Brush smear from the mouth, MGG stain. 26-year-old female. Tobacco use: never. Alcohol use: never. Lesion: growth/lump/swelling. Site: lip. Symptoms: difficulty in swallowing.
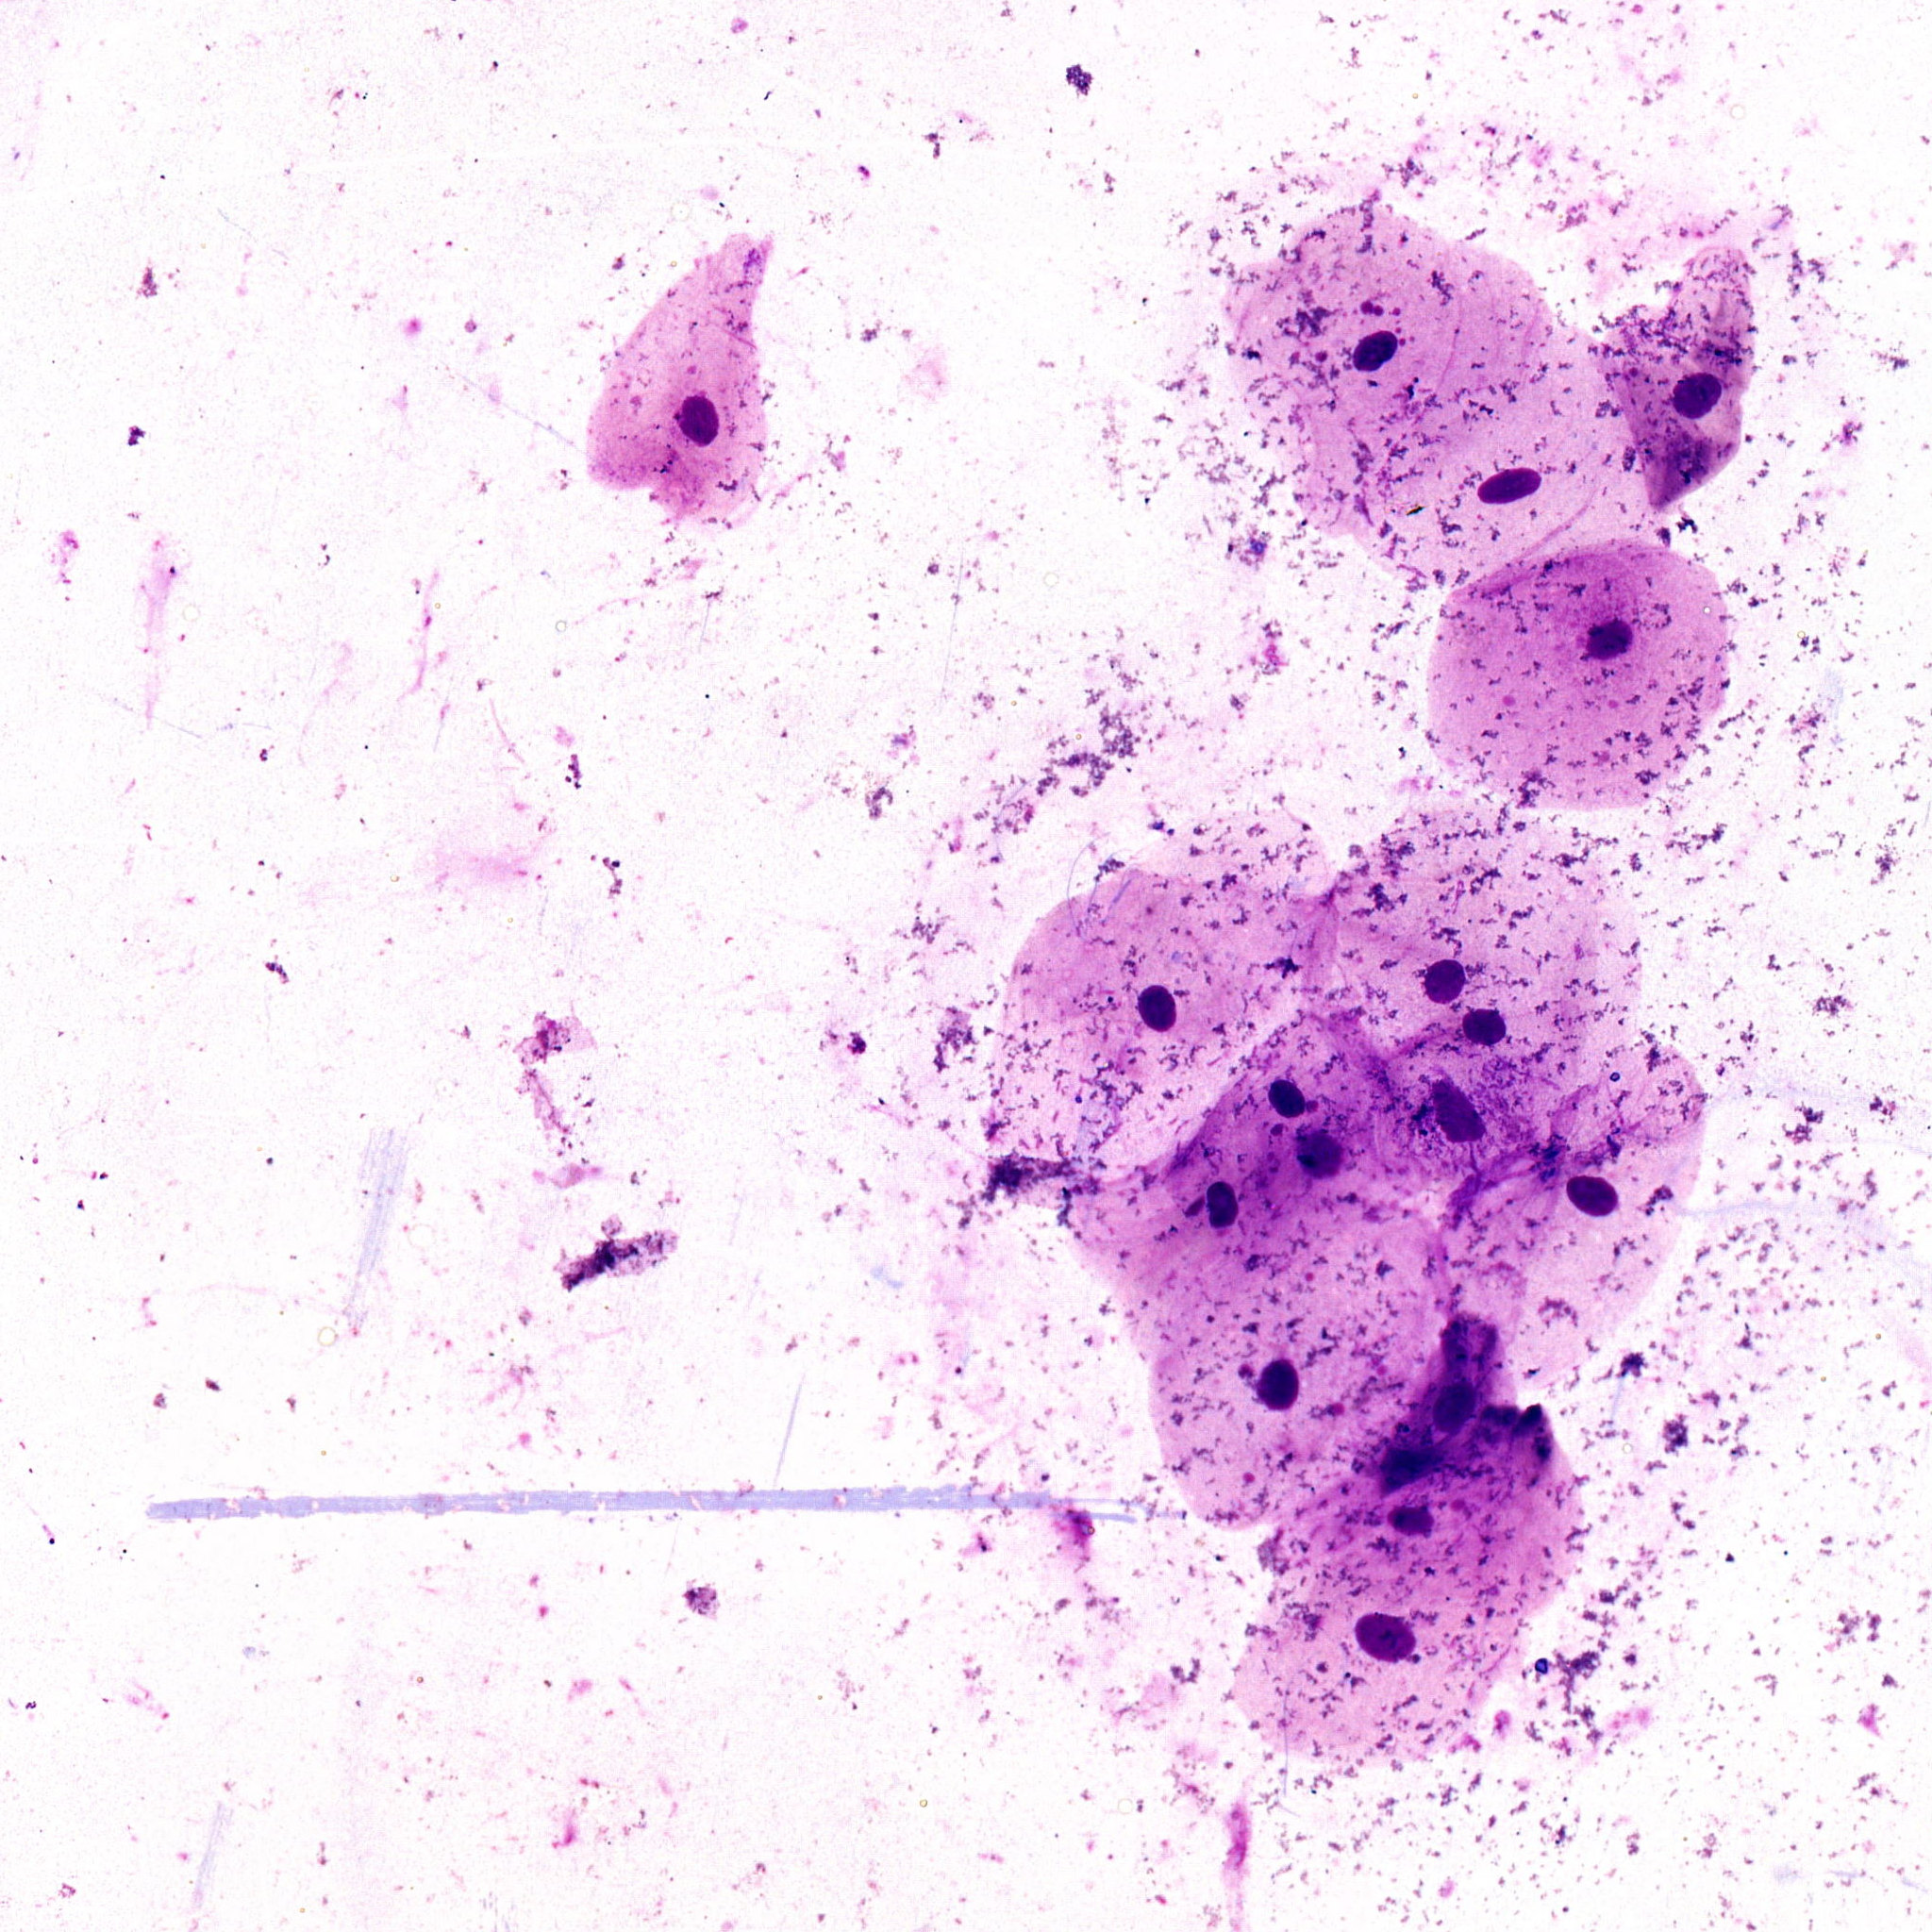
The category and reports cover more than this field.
Cytological category of the sample: I of IV, benign squamous cells without atypia.
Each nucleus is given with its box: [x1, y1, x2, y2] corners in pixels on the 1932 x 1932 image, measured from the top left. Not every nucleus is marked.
Nuclei: [1355, 330, 1396, 373]; [1673, 373, 1720, 419]; [674, 394, 720, 447]; [1477, 467, 1541, 505]; [1586, 619, 1633, 658]; [1424, 960, 1463, 1004]; [1138, 985, 1177, 1032]; [1460, 1009, 1506, 1043]; [1269, 1081, 1305, 1115]; [1432, 1079, 1485, 1141]; [1298, 1134, 1339, 1175]; [1566, 1174, 1618, 1216]; [1206, 1182, 1239, 1229]; [1256, 1357, 1299, 1410]; [1434, 1386, 1473, 1431]; [1388, 1508, 1433, 1533]; [1356, 1613, 1417, 1662]
First report, for the patient: Mucous extravasation cyst.
Second report, for this slide: Normal.